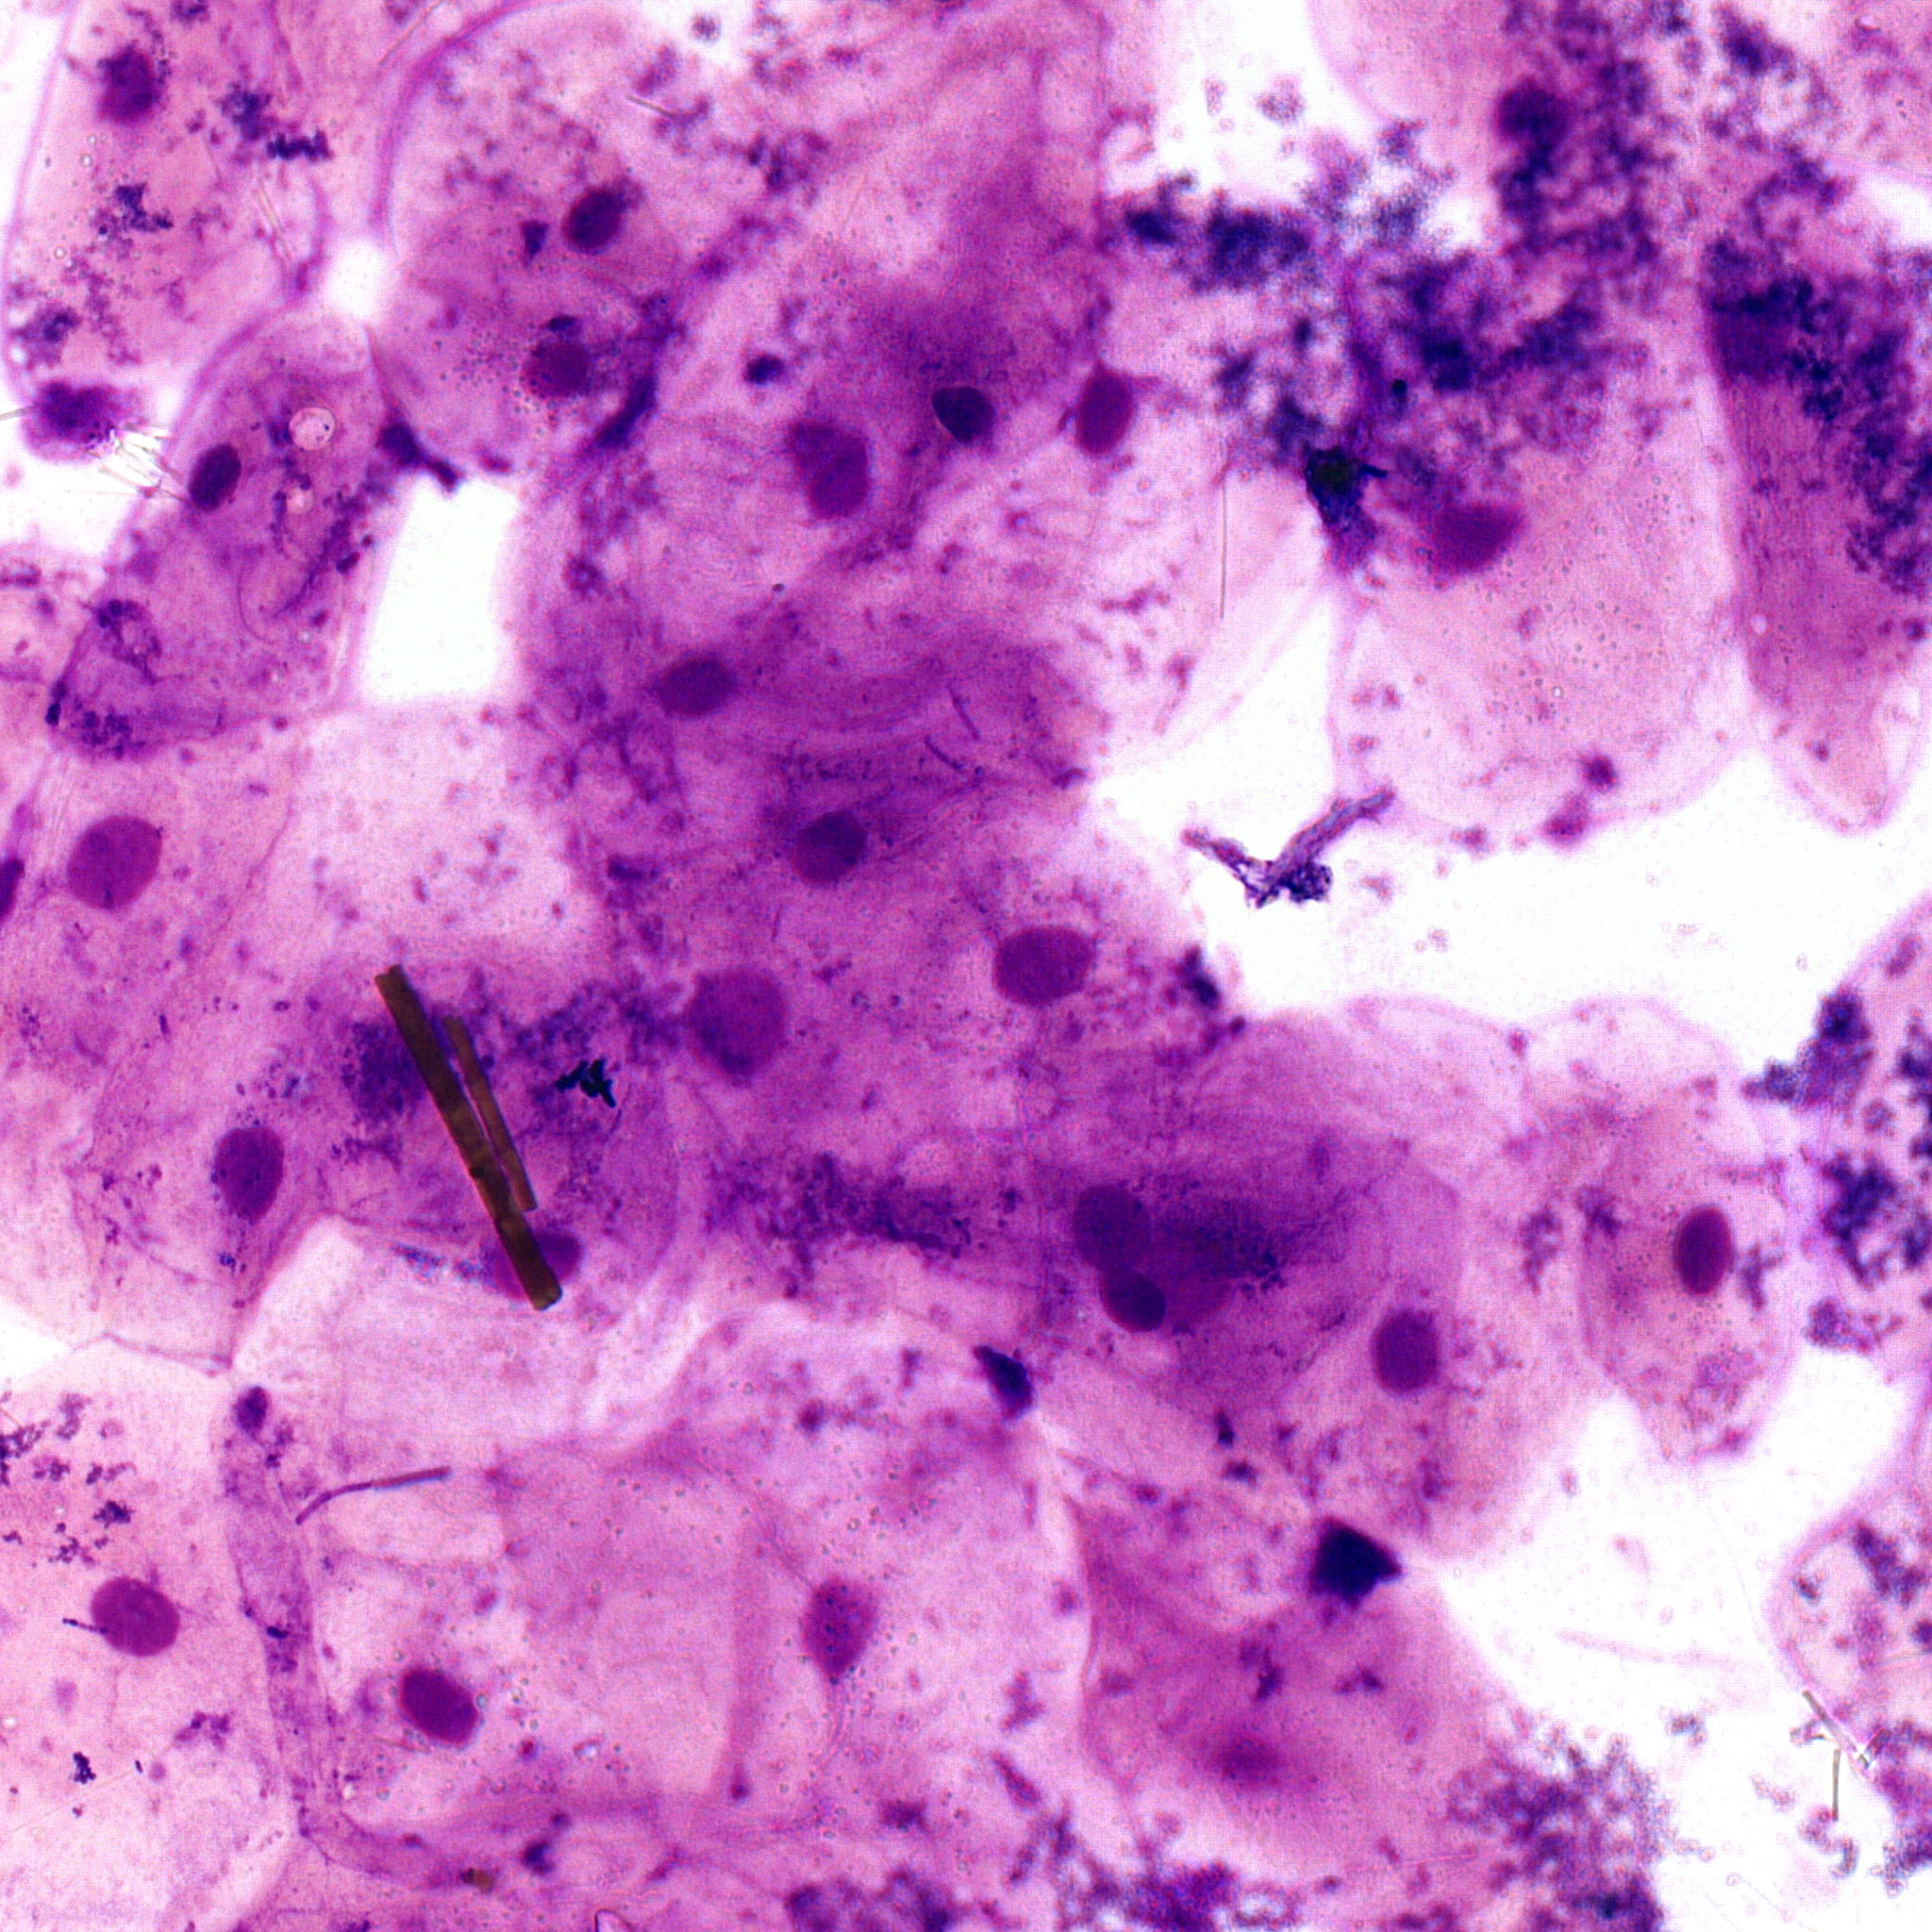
Oral exfoliative cytology (brush sample), MGG stain.
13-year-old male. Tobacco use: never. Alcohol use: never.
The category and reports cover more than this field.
The sample was graded category I on a scale from I to IV: normal or benign squamous epithelial cells, no cytological atypia.
Original report on the patient: Normal.
Later read of this slide: NILM.
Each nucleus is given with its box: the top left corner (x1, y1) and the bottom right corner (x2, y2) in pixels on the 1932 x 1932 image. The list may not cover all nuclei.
Nuclei: x1=97, y1=42, x2=168, y2=124; x1=564, y1=186, x2=628, y2=252; x1=518, y1=341, x2=584, y2=400; x1=1068, y1=364, x2=1137, y2=458; x1=790, y1=421, x2=872, y2=519; x1=188, y1=443, x2=241, y2=510; x1=1420, y1=497, x2=1524, y2=584; x1=653, y1=654, x2=735, y2=717; x1=789, y1=809, x2=868, y2=885; x1=66, y1=816, x2=162, y2=909; x1=992, y1=925, x2=1095, y2=1007; x1=683, y1=967, x2=788, y2=1078; x1=210, y1=1124, x2=284, y2=1222; x1=1073, y1=1184, x2=1150, y2=1267; x1=1671, y1=1207, x2=1735, y2=1296; x1=1101, y1=1270, x2=1166, y2=1331; x1=1370, y1=1308, x2=1441, y2=1394; x1=90, y1=1576, x2=179, y2=1657; x1=800, y1=1577, x2=877, y2=1684; x1=396, y1=1665, x2=479, y2=1745